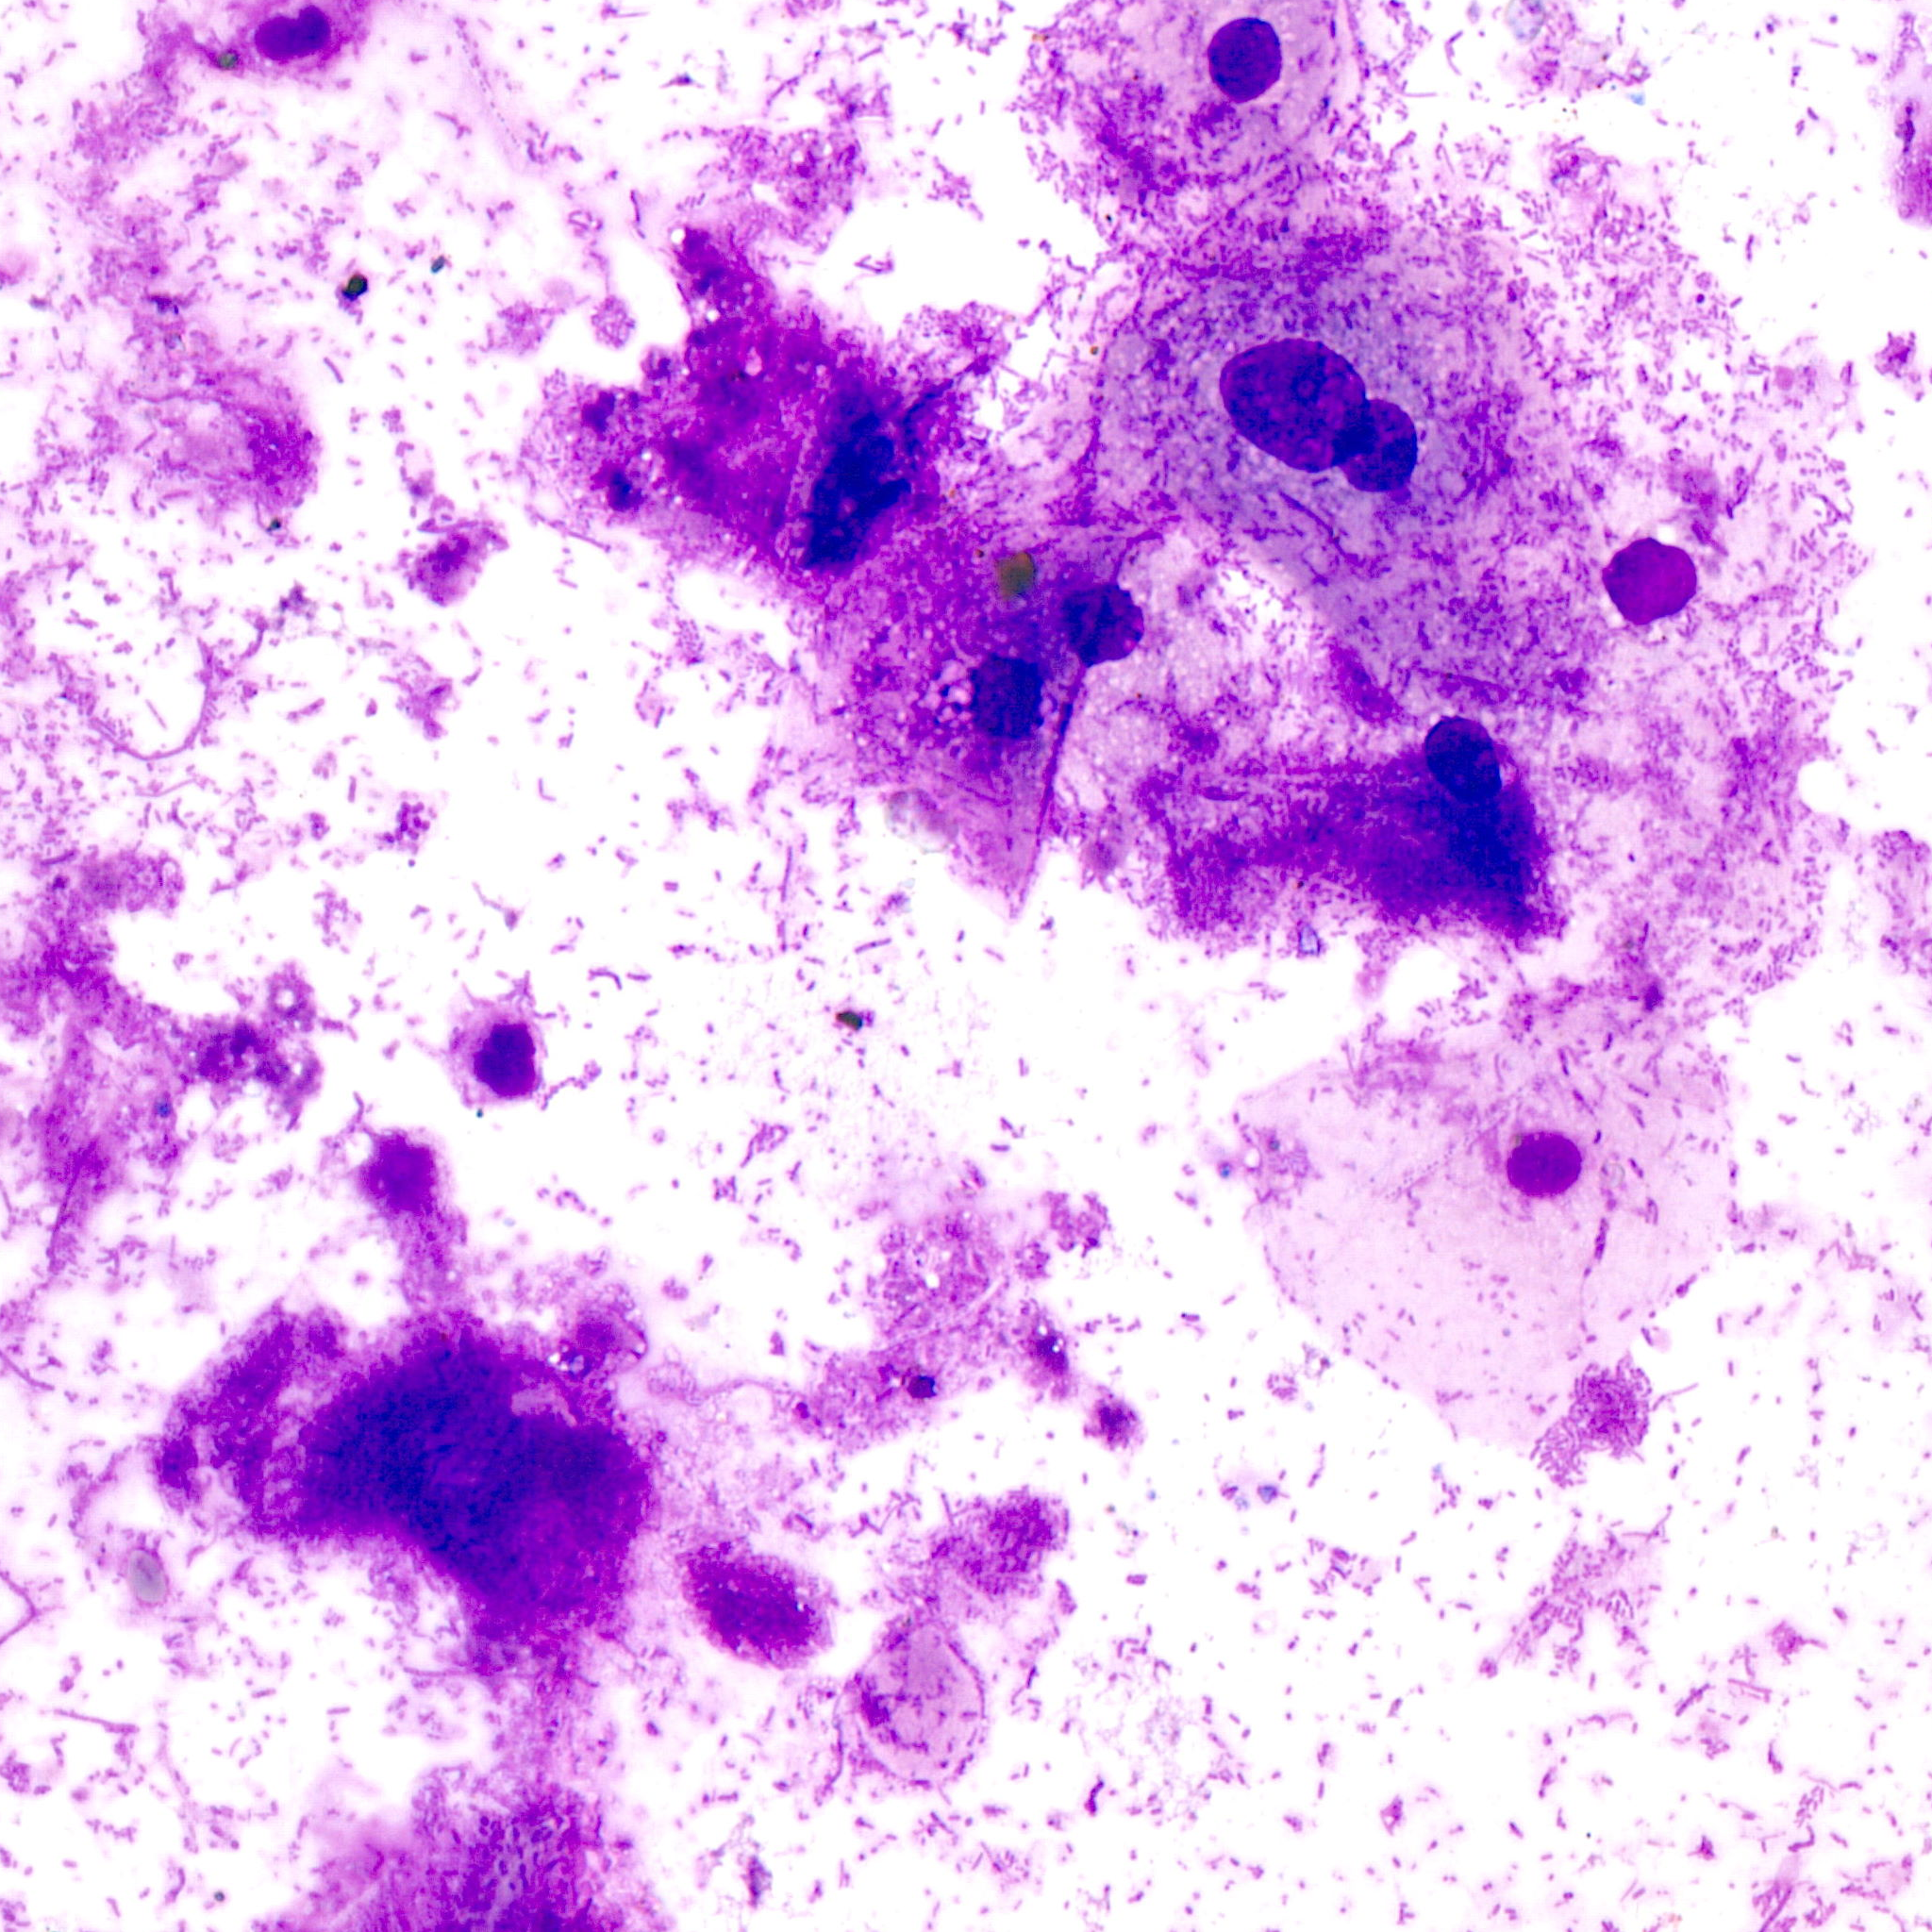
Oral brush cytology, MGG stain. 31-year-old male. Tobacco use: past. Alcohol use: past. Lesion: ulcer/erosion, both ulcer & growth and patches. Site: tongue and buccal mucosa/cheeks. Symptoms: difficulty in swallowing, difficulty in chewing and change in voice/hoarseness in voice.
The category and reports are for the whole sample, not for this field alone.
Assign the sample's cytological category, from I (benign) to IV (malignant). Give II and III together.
Category II or III: changes from mild to suspicious, short of a definite malignant diagnosis.
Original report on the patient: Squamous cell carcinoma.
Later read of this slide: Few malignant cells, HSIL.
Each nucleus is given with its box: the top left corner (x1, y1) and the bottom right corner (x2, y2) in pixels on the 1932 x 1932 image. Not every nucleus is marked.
Nuclei: x1=255, y1=10, x2=329, y2=62; x1=1208, y1=19, x2=1280, y2=104; x1=1221, y1=340, x2=1367, y2=469; x1=1343, y1=399, x2=1415, y2=491; x1=1604, y1=539, x2=1696, y2=624; x1=1063, y1=586, x2=1141, y2=664; x1=970, y1=658, x2=1038, y2=739; x1=1425, y1=718, x2=1500, y2=802; x1=1508, y1=1134, x2=1581, y2=1196